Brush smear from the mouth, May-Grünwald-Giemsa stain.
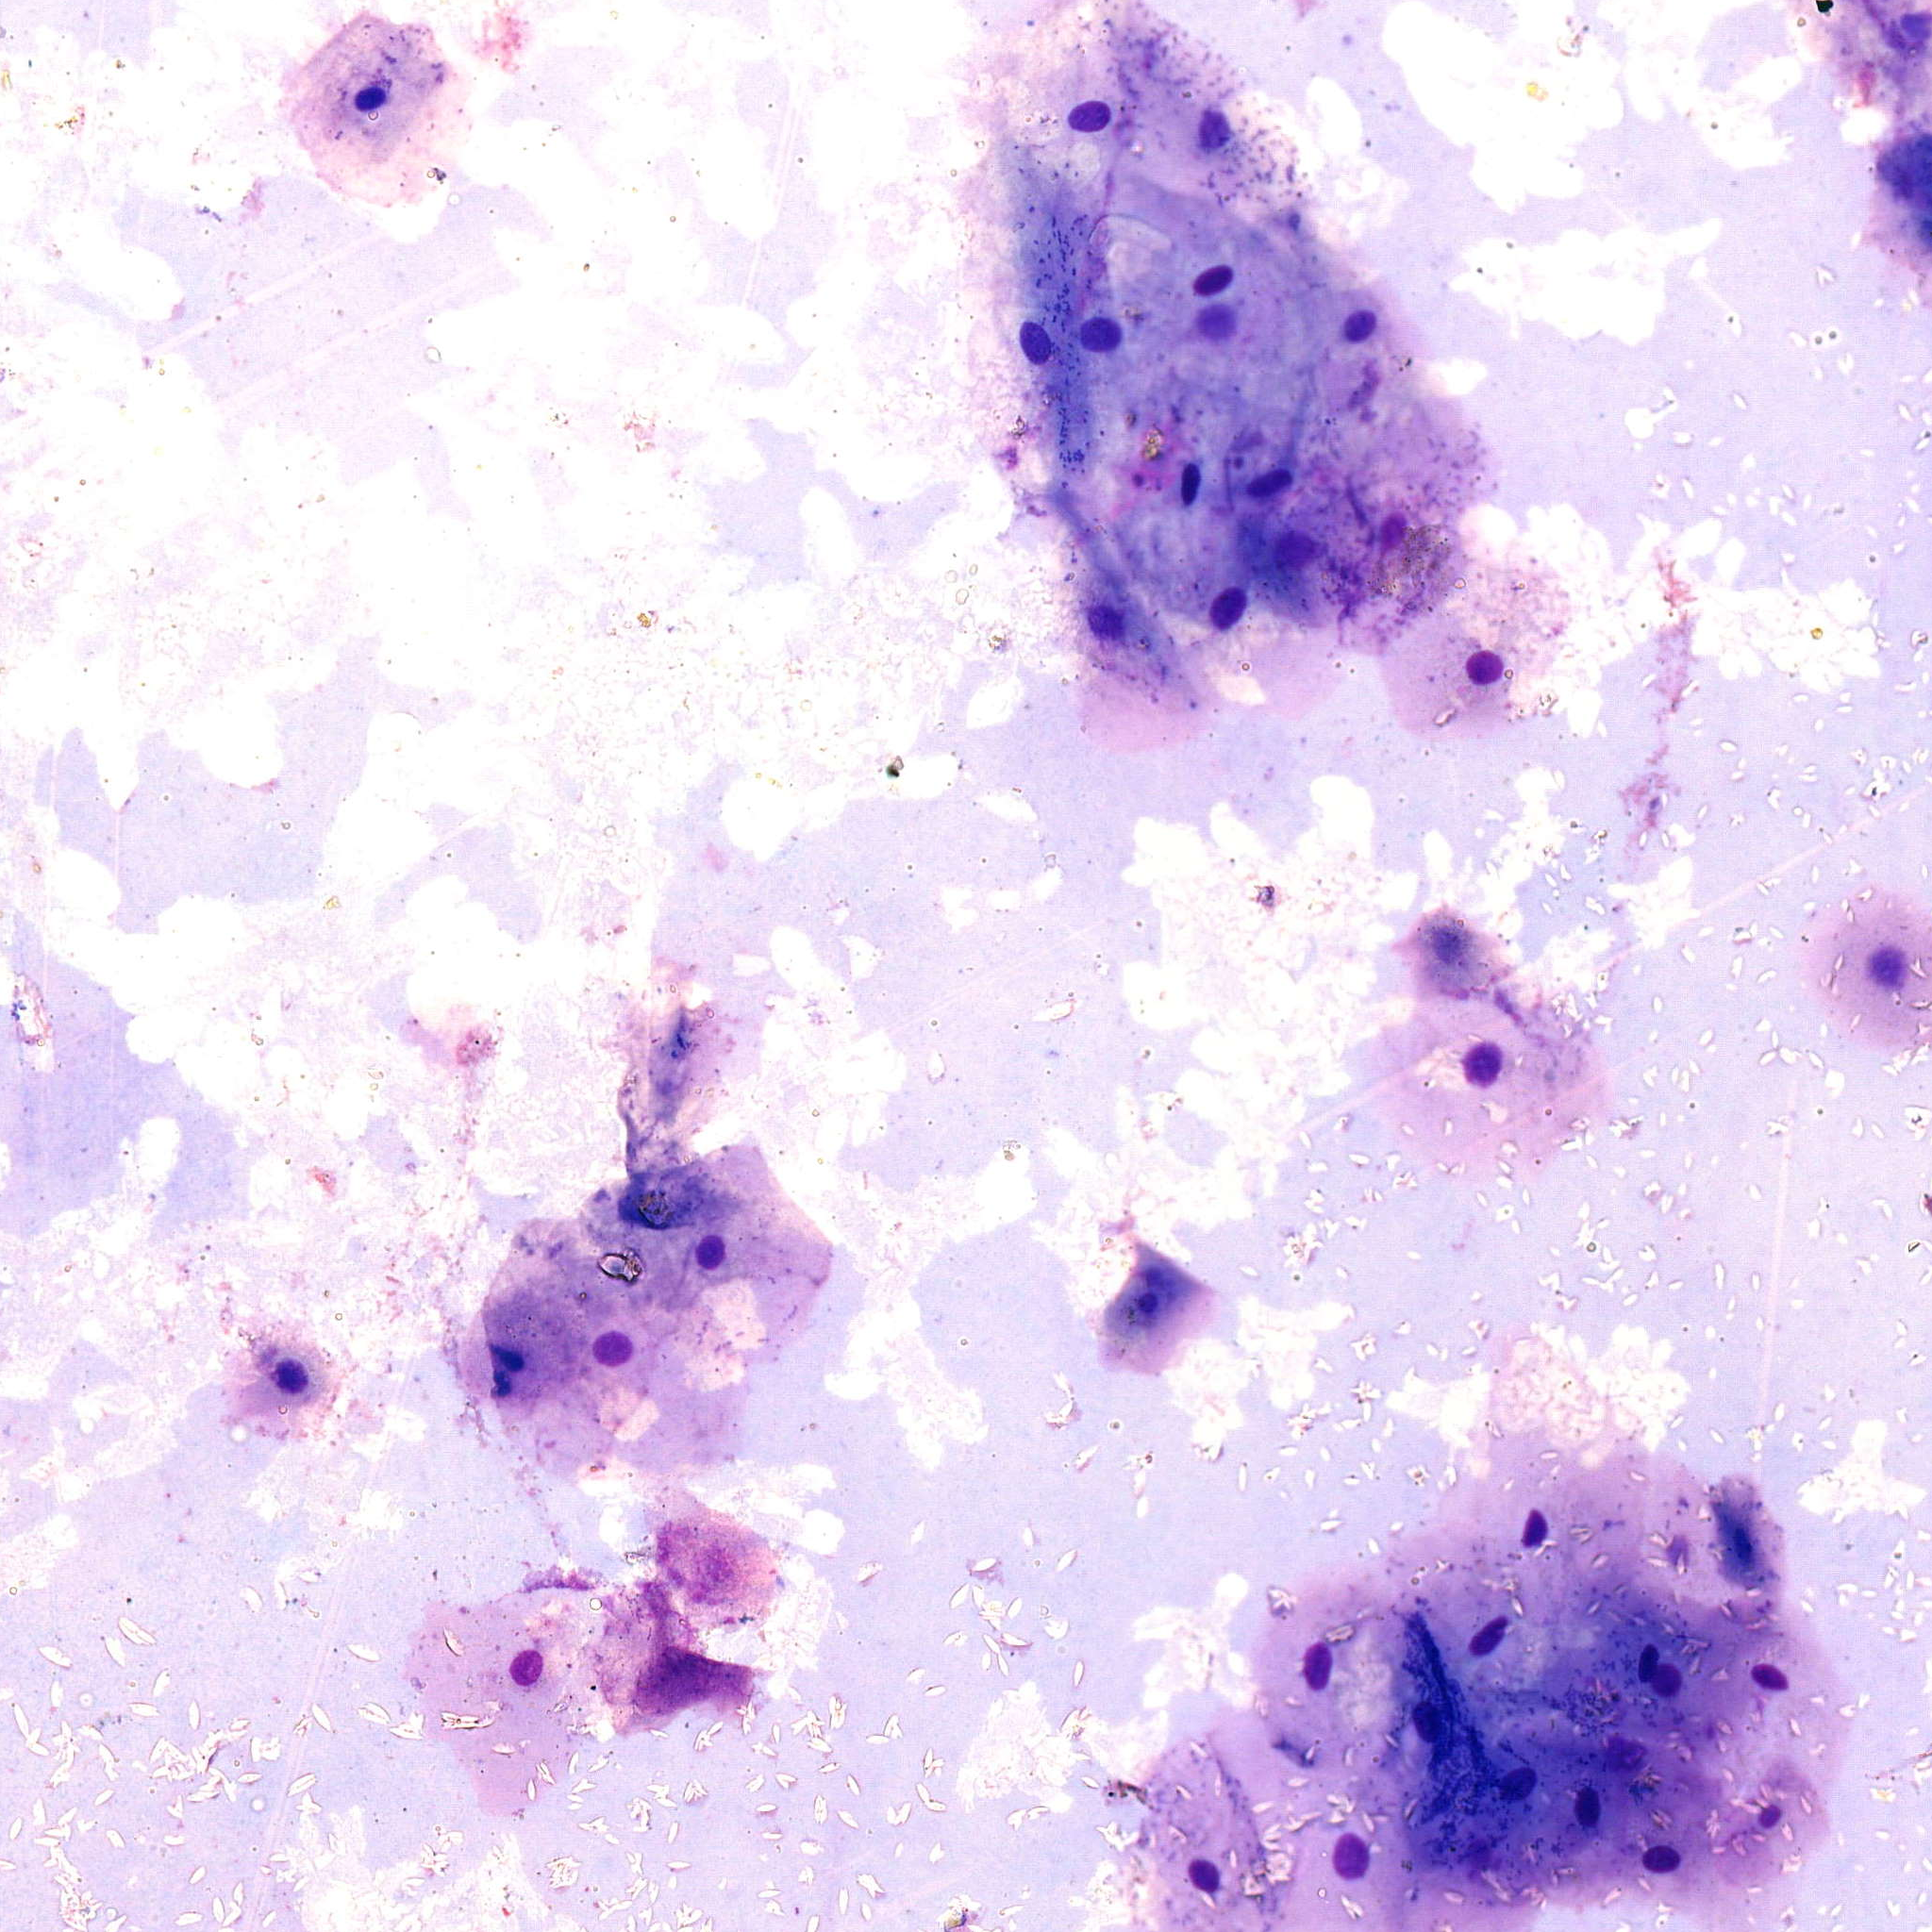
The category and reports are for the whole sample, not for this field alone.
Cytological category of the sample: II or III of IV, mild changes up to atypical or suspicious cells, not definitely malignant.
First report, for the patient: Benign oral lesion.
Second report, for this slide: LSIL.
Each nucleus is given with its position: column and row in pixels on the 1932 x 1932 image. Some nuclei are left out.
Nuclei: column 370, row 98; column 1089, row 116; column 1215, row 129; column 1213, row 280; column 1360, row 325; column 1101, row 333; column 1036, row 342; column 1269, row 483; column 1191, row 483; column 1295, row 551; column 1228, row 608; column 1105, row 622; column 1484, row 668; column 1887, row 966; column 1482, row 1065; column 710, row 1252; column 1148, row 1303; column 613, row 1349; column 291, row 1375; column 1535, row 1528; column 1742, row 1545; column 1488, row 1636; column 1317, row 1665; column 526, row 1667; column 1770, row 1677; column 1665, row 1681; column 1428, row 1723; column 1627, row 1753; column 1518, row 1783; column 1587, row 1808; column 1350, row 1856; column 1661, row 1858; column 1204, row 1877